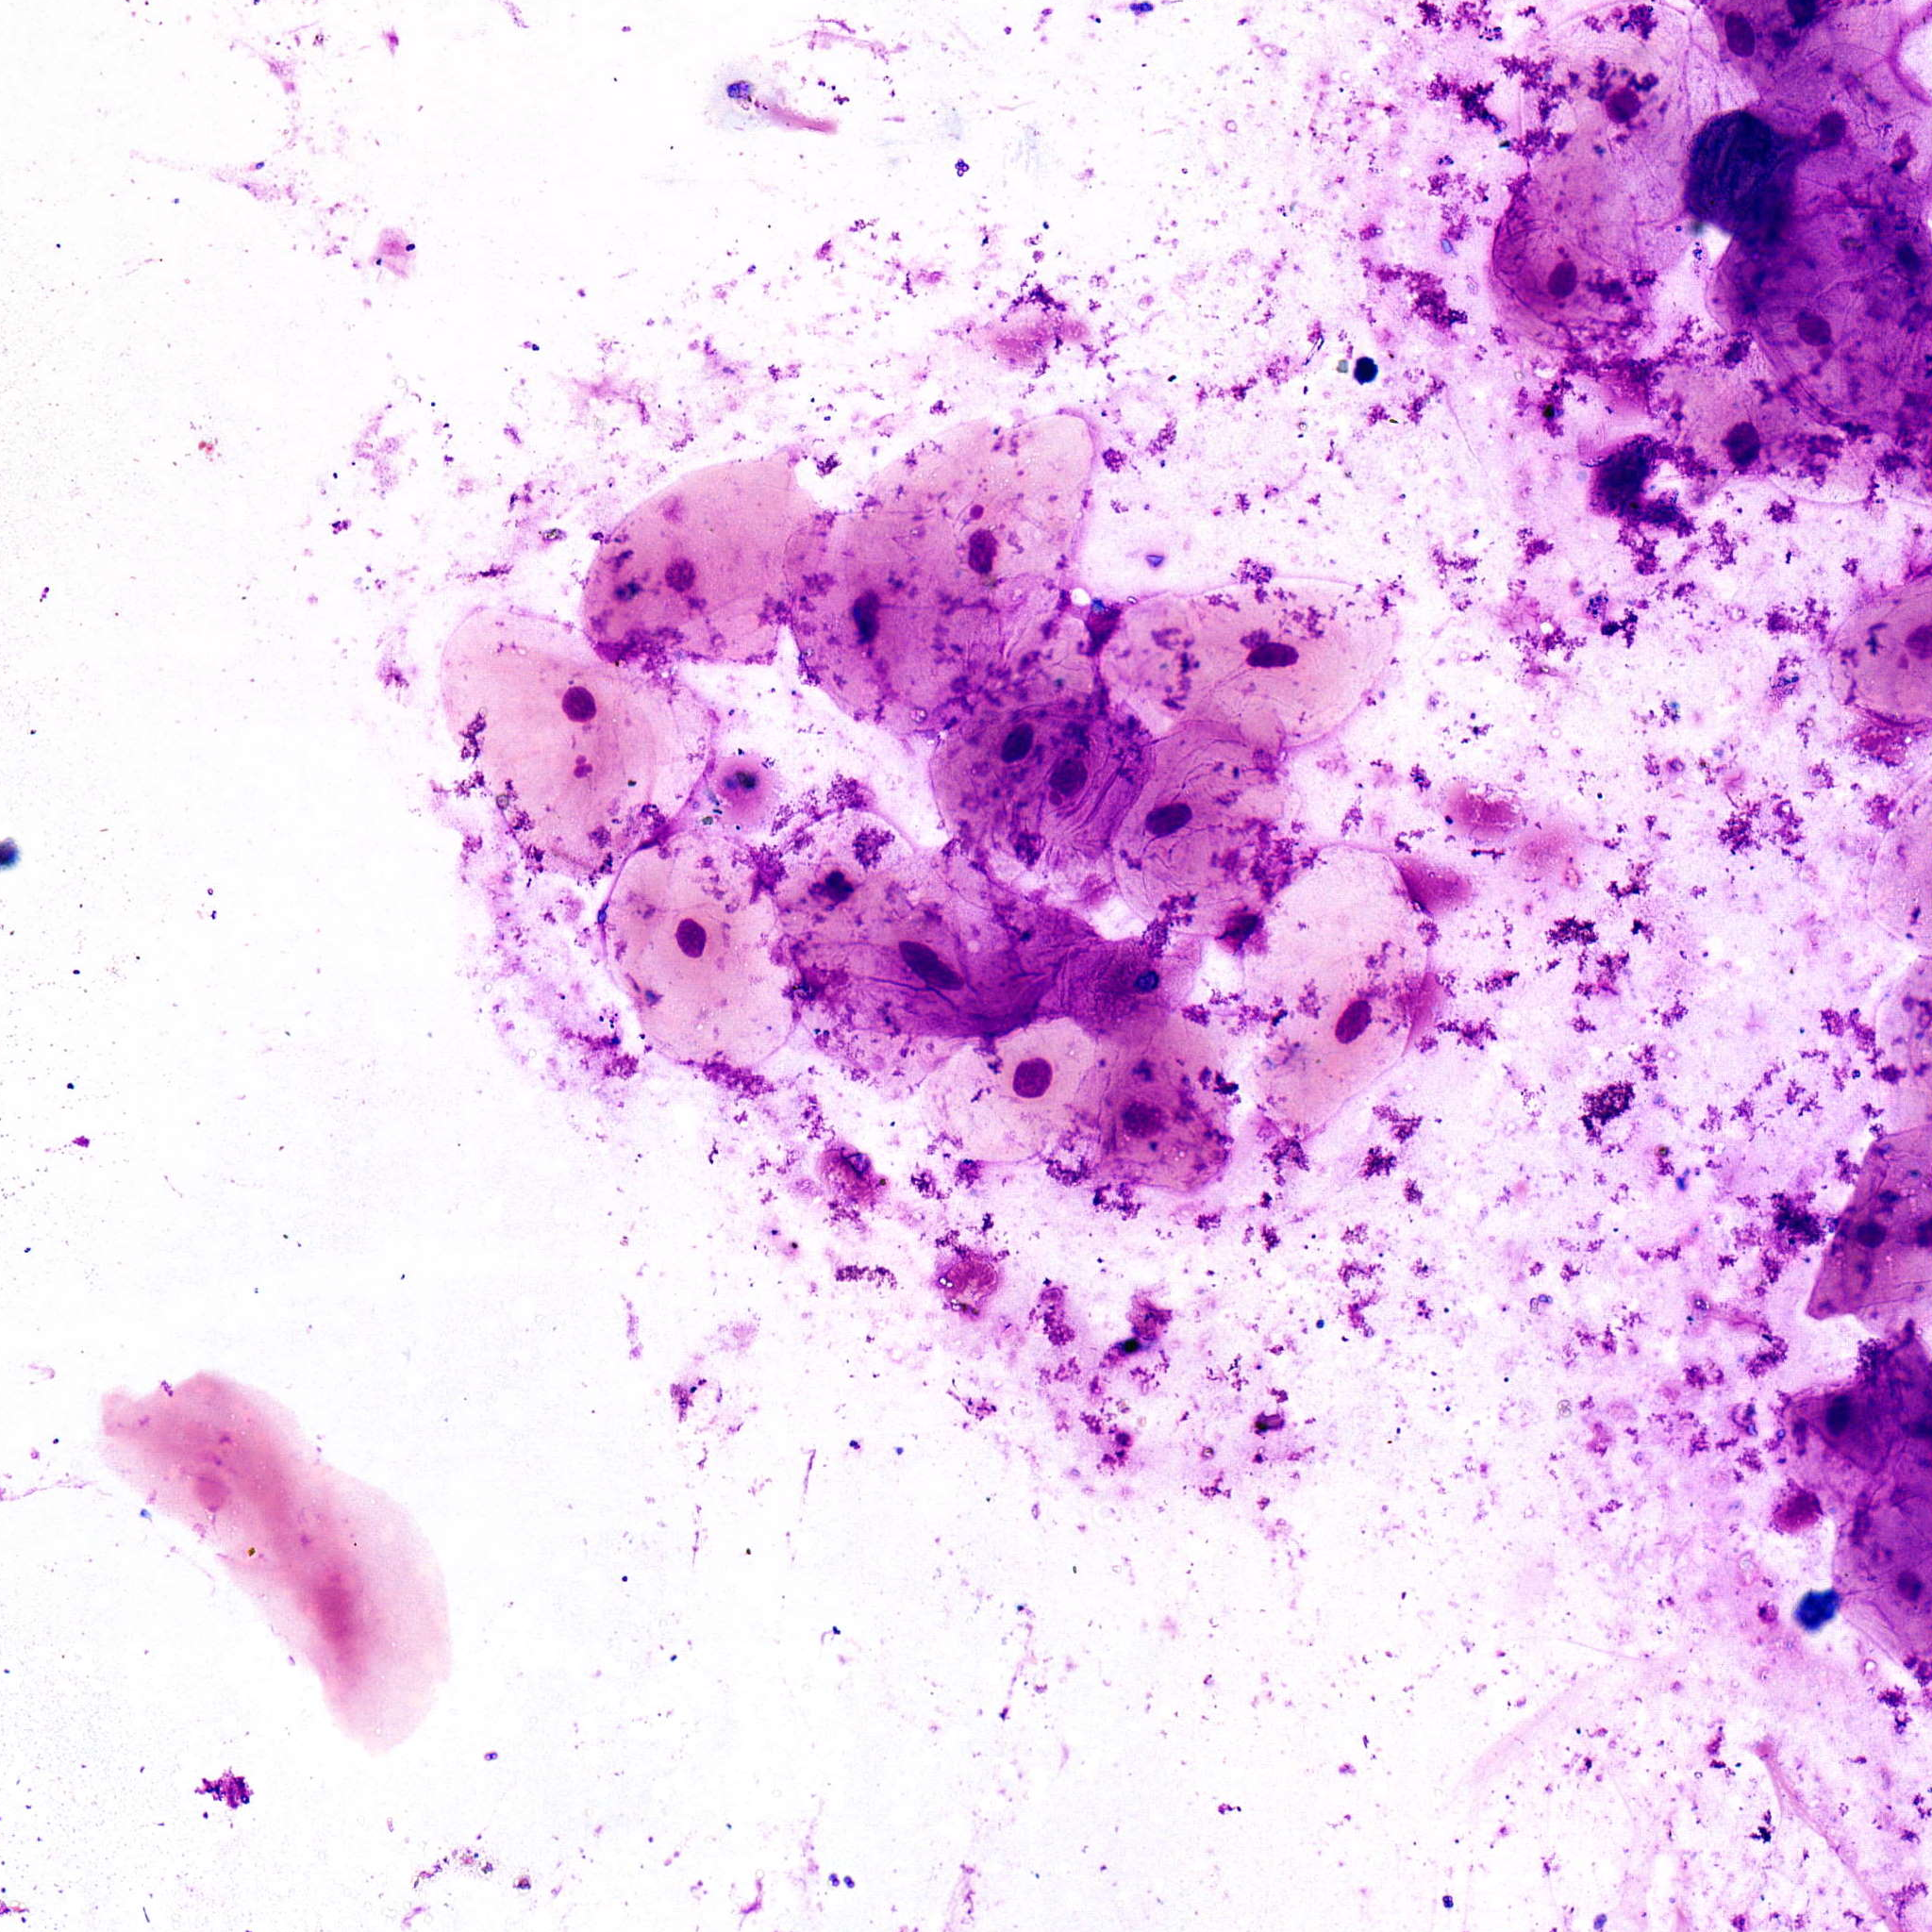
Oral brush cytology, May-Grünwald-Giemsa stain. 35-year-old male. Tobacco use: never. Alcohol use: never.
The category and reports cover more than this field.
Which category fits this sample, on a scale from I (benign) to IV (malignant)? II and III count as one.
Category I: normal or benign squamous epithelial cells, no cytological atypia.
First report, for the patient: Normal.
Second report, for this slide: Normal.
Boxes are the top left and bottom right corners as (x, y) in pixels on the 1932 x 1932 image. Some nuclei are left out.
Nuclei: (1724, 9), (1755, 56); (1604, 85), (1641, 125); (1821, 110), (1845, 147); (1896, 241), (1923, 275); (1546, 258), (1578, 299); (1796, 315), (1832, 344); (1728, 424), (1759, 466); (966, 528), (998, 575); (664, 558), (695, 592); (855, 591), (876, 635); (1906, 625), (1932, 659); (1245, 641), (1298, 667); (561, 686), (595, 722); (1003, 725), (1033, 761); (1048, 758), (1087, 795); (1143, 803), (1191, 838); (675, 918), (706, 958); (912, 952), (962, 989); (1135, 972), (1158, 991); (1334, 999), (1371, 1043); (1012, 1058), (1052, 1097); (1122, 1101), (1164, 1137); (1856, 1224), (1886, 1247); (1824, 1396), (1850, 1436)